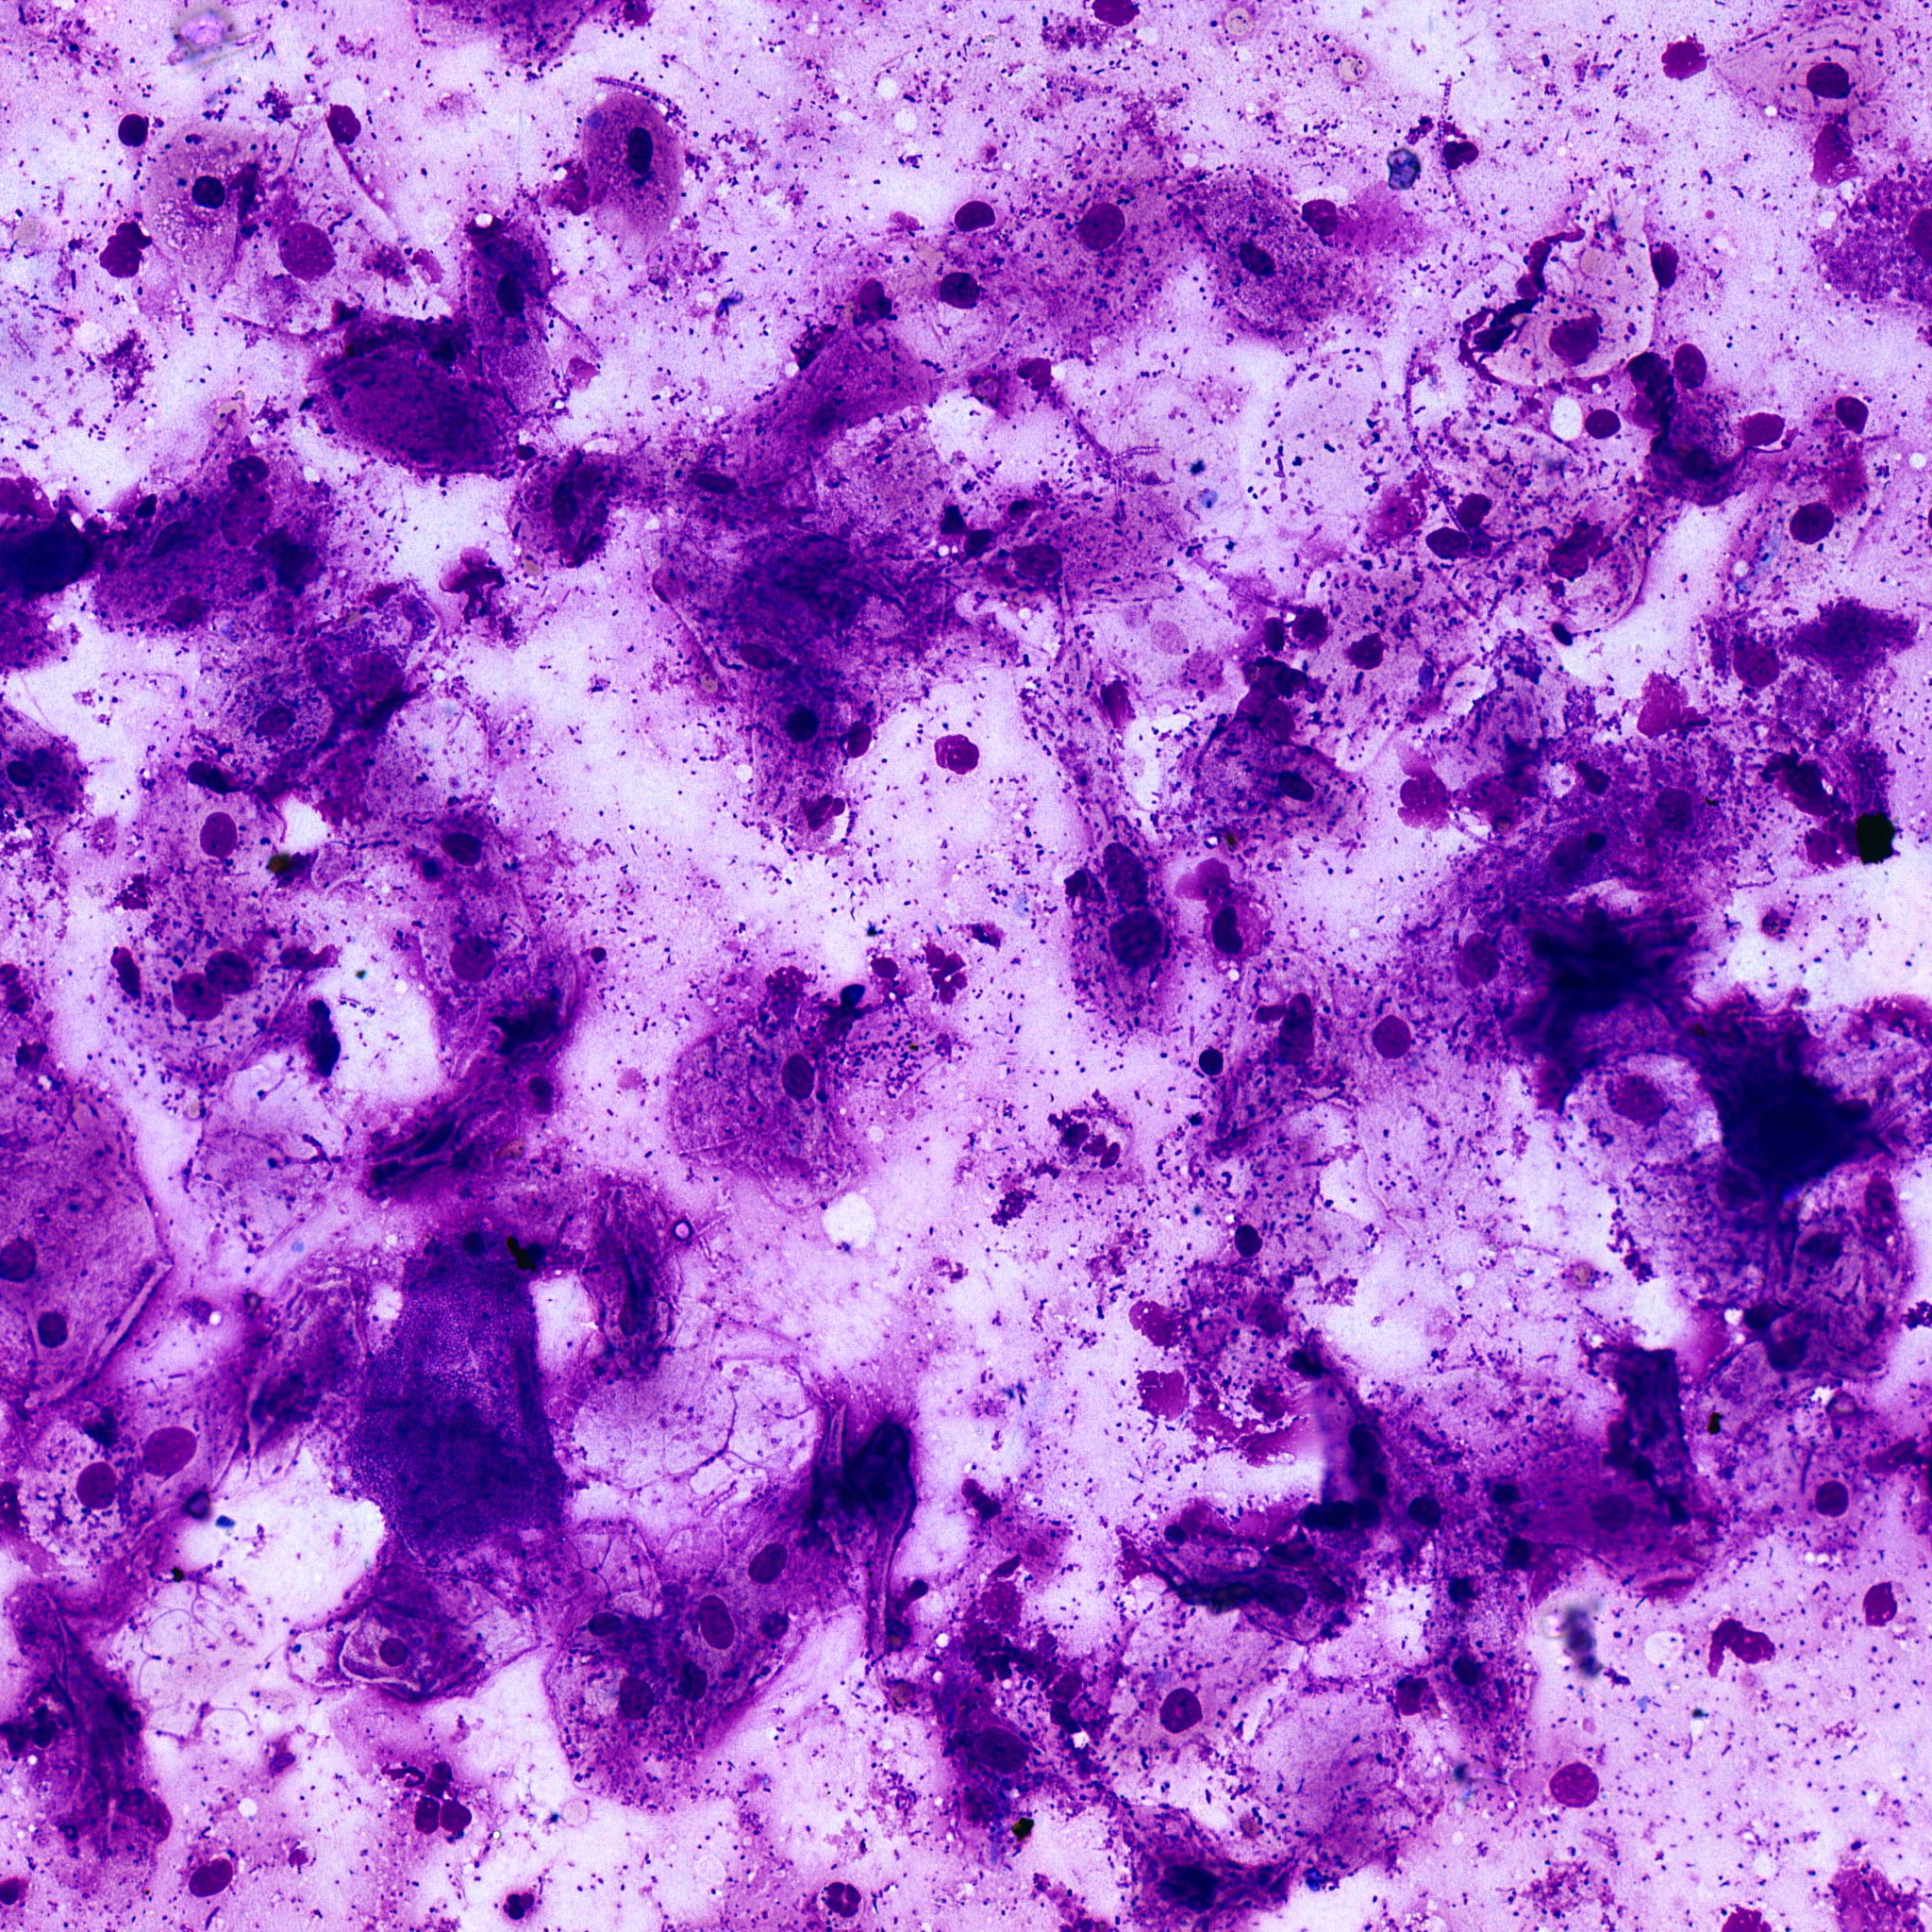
Oral brush cytology, MGG stain.
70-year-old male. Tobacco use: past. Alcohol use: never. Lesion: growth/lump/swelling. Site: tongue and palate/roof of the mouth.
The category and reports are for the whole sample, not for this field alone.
Cytological category of the sample: IV of IV, malignant cells with marked atypia.
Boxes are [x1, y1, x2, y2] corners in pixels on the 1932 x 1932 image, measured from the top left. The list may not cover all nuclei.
Nuclei: [278, 222, 335, 280]; [1551, 315, 1604, 364]; [222, 487, 269, 547]; [352, 654, 406, 701]; [1108, 909, 1168, 971]; [205, 950, 254, 996]; [174, 974, 222, 1020]; [1606, 1075, 1670, 1128]; [0, 1236, 37, 1282]; [142, 1425, 197, 1477]; [74, 1460, 120, 1511]
Patient's initial cytology report: Squamous cell carcinoma.
Review of this slide: Bizarre cells are present; SCC.